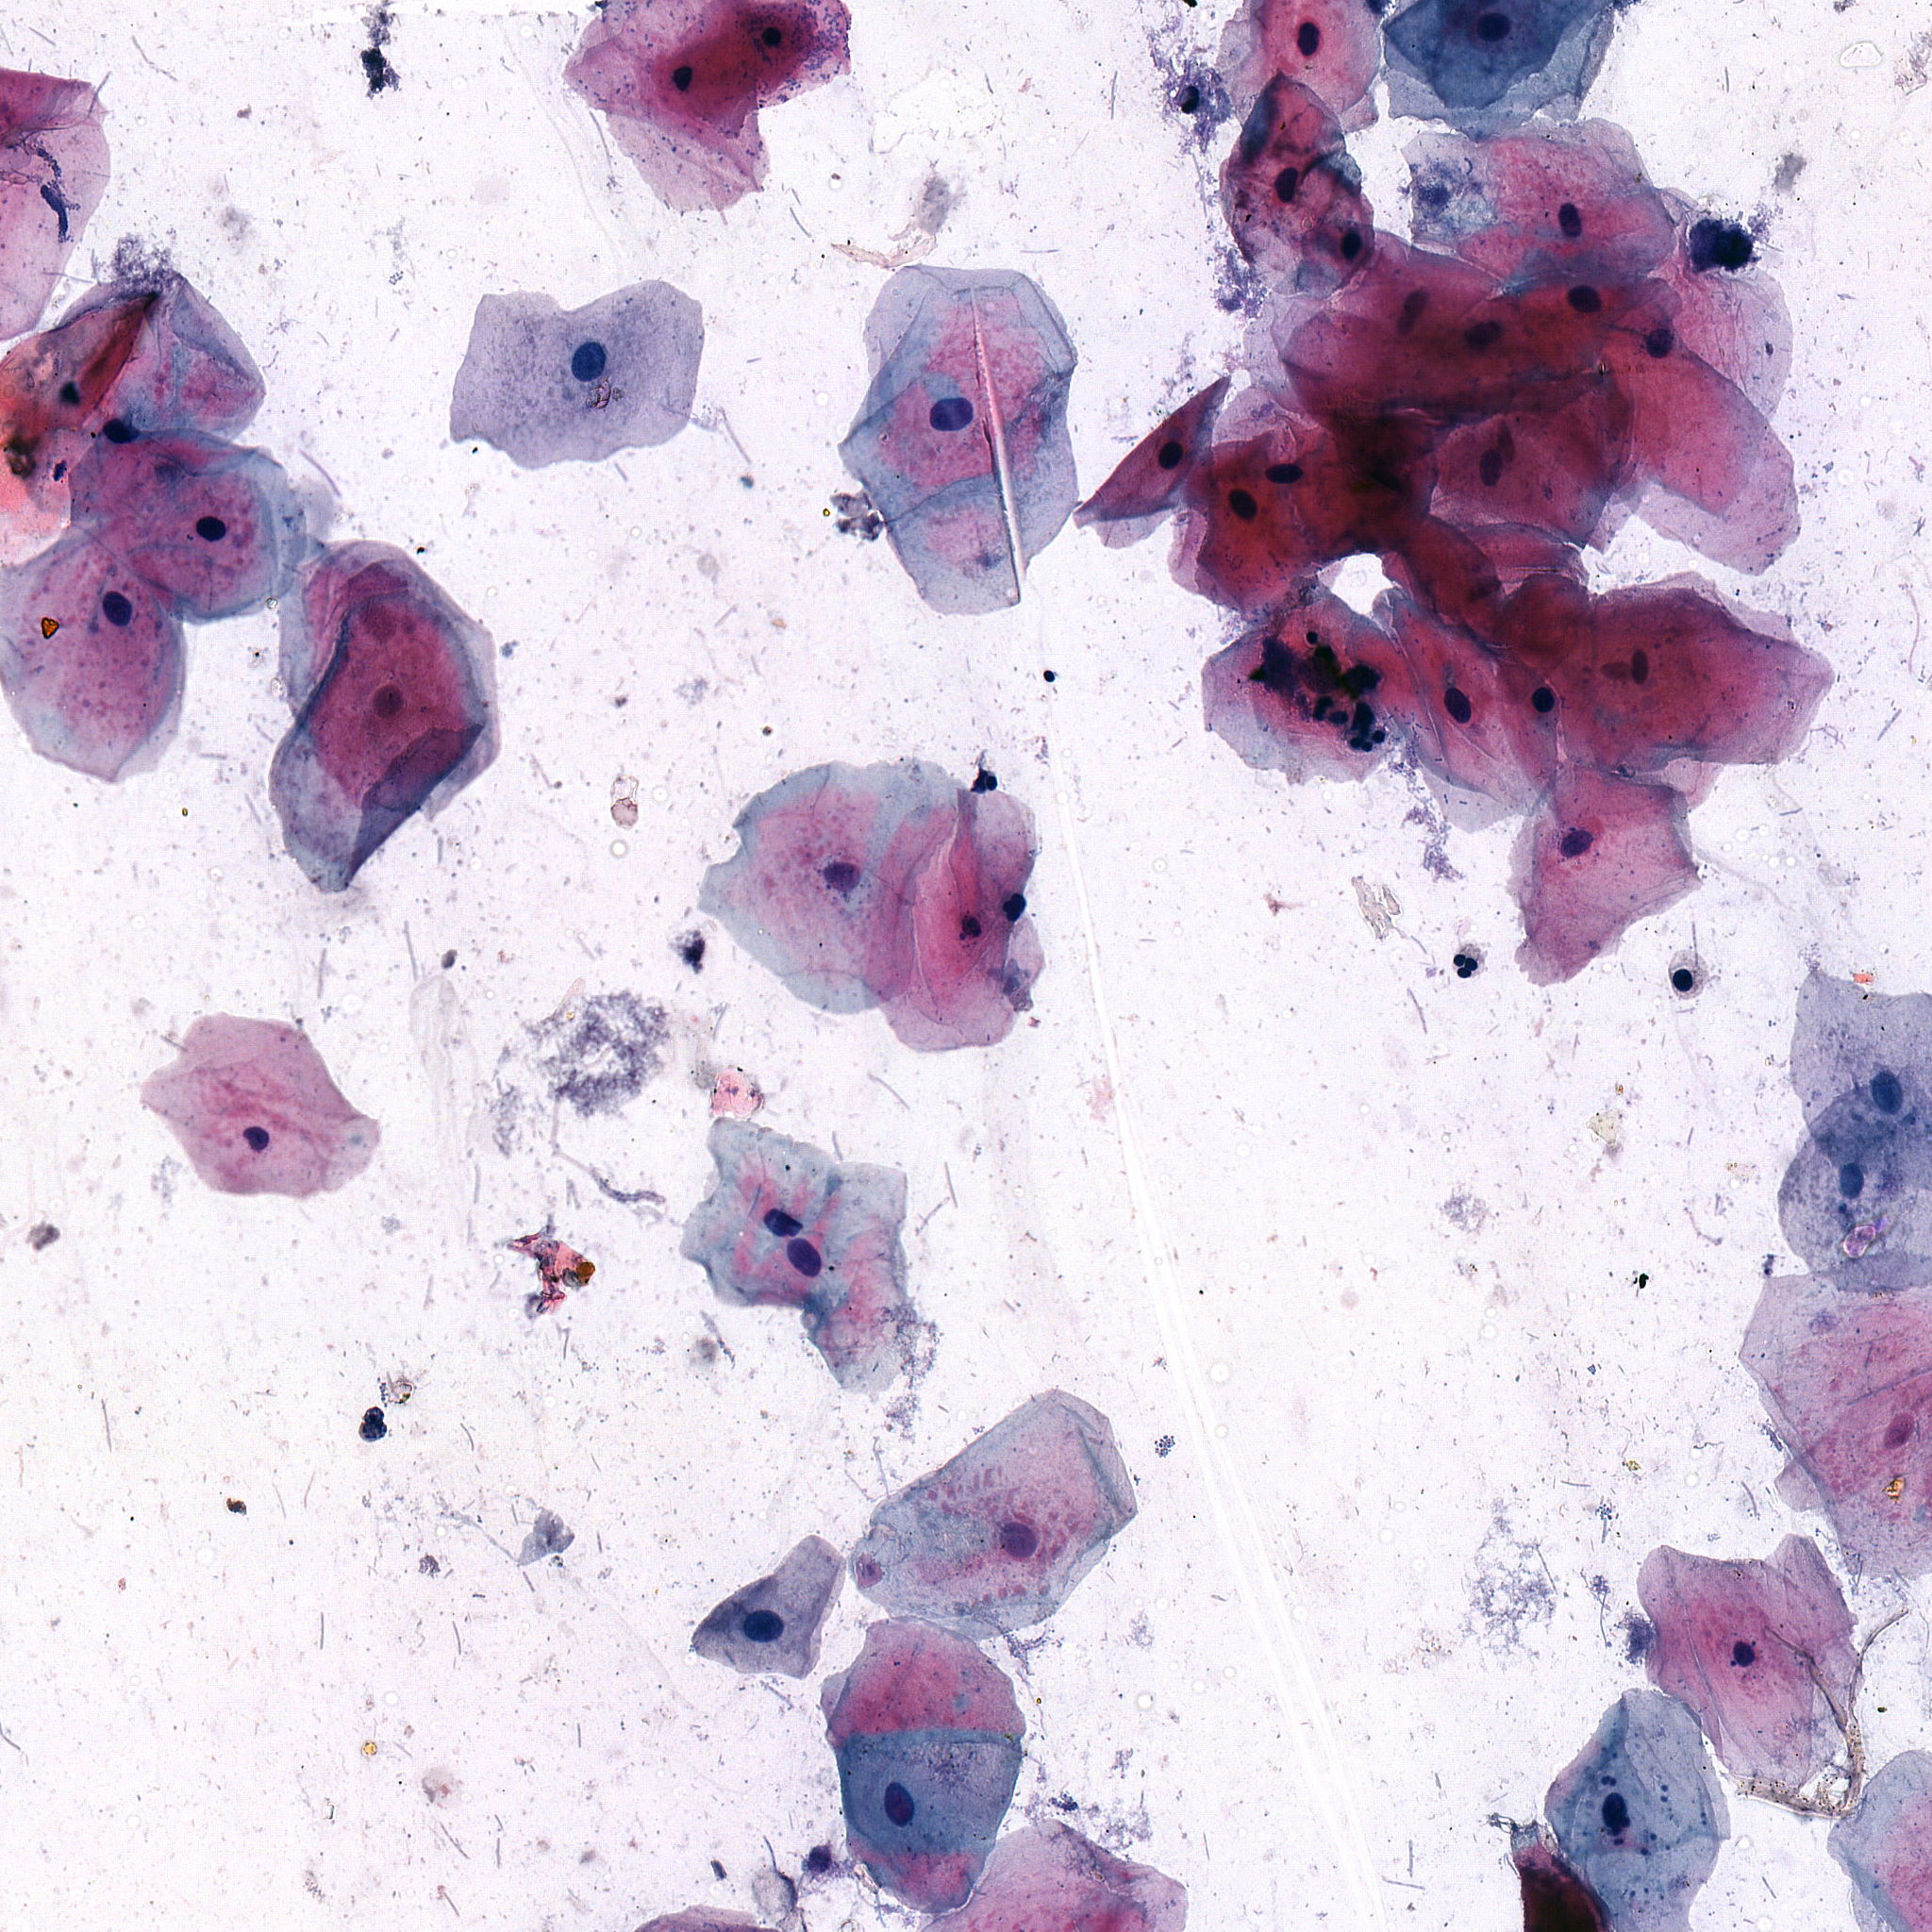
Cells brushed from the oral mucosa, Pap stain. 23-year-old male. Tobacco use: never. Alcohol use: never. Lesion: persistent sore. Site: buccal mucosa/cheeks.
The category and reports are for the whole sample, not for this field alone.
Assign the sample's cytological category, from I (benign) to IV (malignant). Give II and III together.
Category I: benign squamous cells without atypia.
Patient's initial cytology report: Normal.
Review of this slide: NILM.
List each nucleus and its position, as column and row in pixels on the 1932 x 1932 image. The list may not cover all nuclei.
Nuclei: column 1494, row 27; column 771, row 36; column 1309, row 38; column 683, row 78; column 1286, row 185; column 1570, row 220; column 1585, row 300; column 1414, row 313; column 1484, row 335; column 1660, row 342; column 589, row 362; column 951, row 414; column 122, row 431; column 1171, row 455; column 1490, row 467; column 1284, row 474; column 1241, row 503; column 211, row 529; column 1485, row 588; column 118, row 608; column 377, row 621; column 1640, row 667; column 1317, row 675; column 389, row 699; column 1543, row 700; column 1457, row 706; column 1576, row 844; column 842, row 877; column 971, row 926; column 1886, row 1092; column 255, row 1139; column 1850, row 1181; column 783, row 1223; column 804, row 1258; column 1899, row 1431; column 1019, row 1540; column 765, row 1627; column 1744, row 1654; column 899, row 1805; column 1616, row 1814